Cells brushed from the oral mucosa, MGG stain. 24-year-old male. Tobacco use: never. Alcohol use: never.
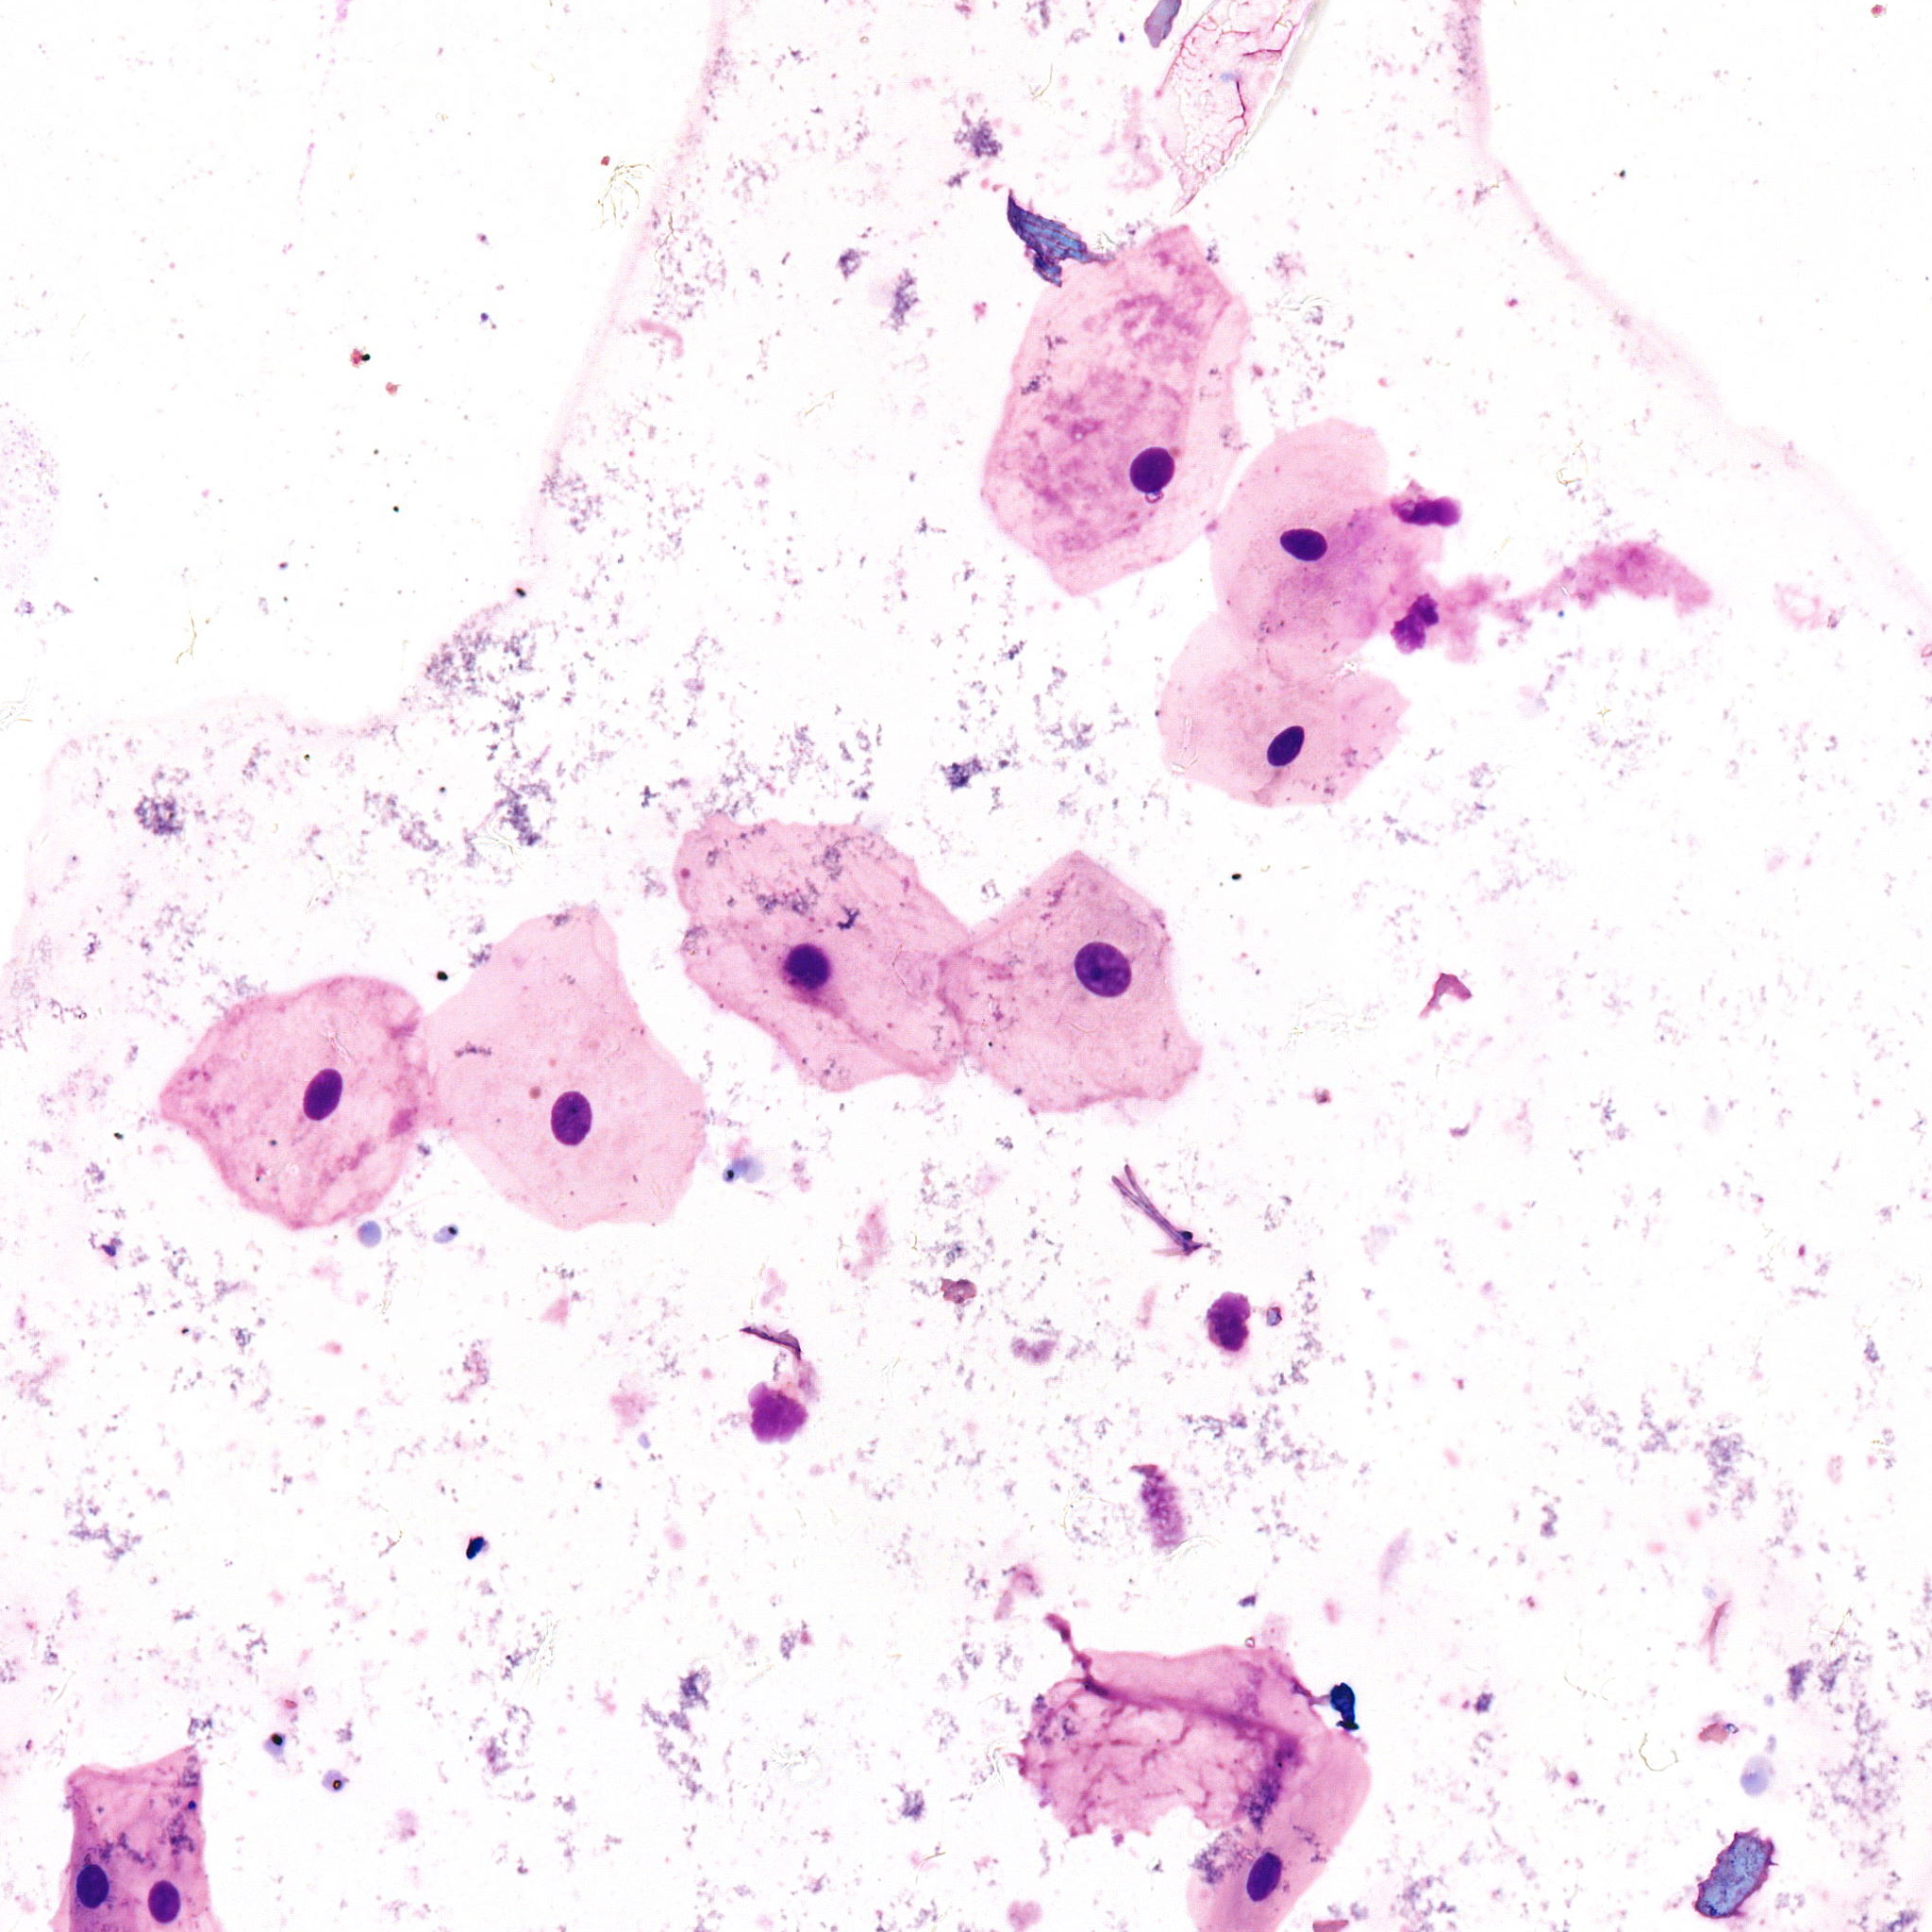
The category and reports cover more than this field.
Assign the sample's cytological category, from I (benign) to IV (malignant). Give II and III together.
Category I: benign squamous cells without atypia.
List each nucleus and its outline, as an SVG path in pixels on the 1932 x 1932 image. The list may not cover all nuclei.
Nucleus at d="M1131 463L1132 483L1135 489L1141 492H1157L1165 489L1171 484L1175 475L1174 457L1164 446H1148L1141 449Z"
Nucleus at d="M1280 536L1281 548L1297 560L1315 562L1323 559L1326 555L1328 541L1324 534L1317 528L1291 527Z"
Nucleus at d="M1266 752L1267 762L1273 768L1279 769L1287 766L1302 749L1305 739L1304 729L1299 725L1285 728L1274 739Z"
Nucleus at d="M787 960L789 972L808 990L821 989L826 986L831 978V963L824 950L819 945H801L790 954Z"
Nucleus at d="M1073 960V967L1077 977L1083 987L1091 993L1102 996H1119L1130 985L1132 966L1125 959L1124 955L1113 944L1108 942H1087L1076 952Z"
Nucleus at d="M301 1098L302 1111L309 1120H322L329 1116L334 1111L341 1094L340 1072L336 1071L335 1068H325L314 1074L305 1088Z"
Nucleus at d="M550 1112L551 1134L555 1141L563 1147H572L581 1142L591 1129V1110L587 1099L580 1091H568L563 1092L556 1100Z"
Nucleus at d="M1246 1885L1248 1900L1260 1903L1267 1899L1275 1889L1280 1877V1862L1277 1855L1266 1853L1258 1858L1252 1868Z"
Nucleus at d="M77 1879V1896L83 1906L97 1907L105 1901L108 1890V1880L102 1868L97 1865L87 1867L81 1872Z"
Nucleus at d="M148 1890V1906L155 1922L161 1924H170L175 1921L179 1912V1890L171 1880L158 1881L151 1885Z"
First report, for the patient: Normal.
Second report, for this slide: Normal.